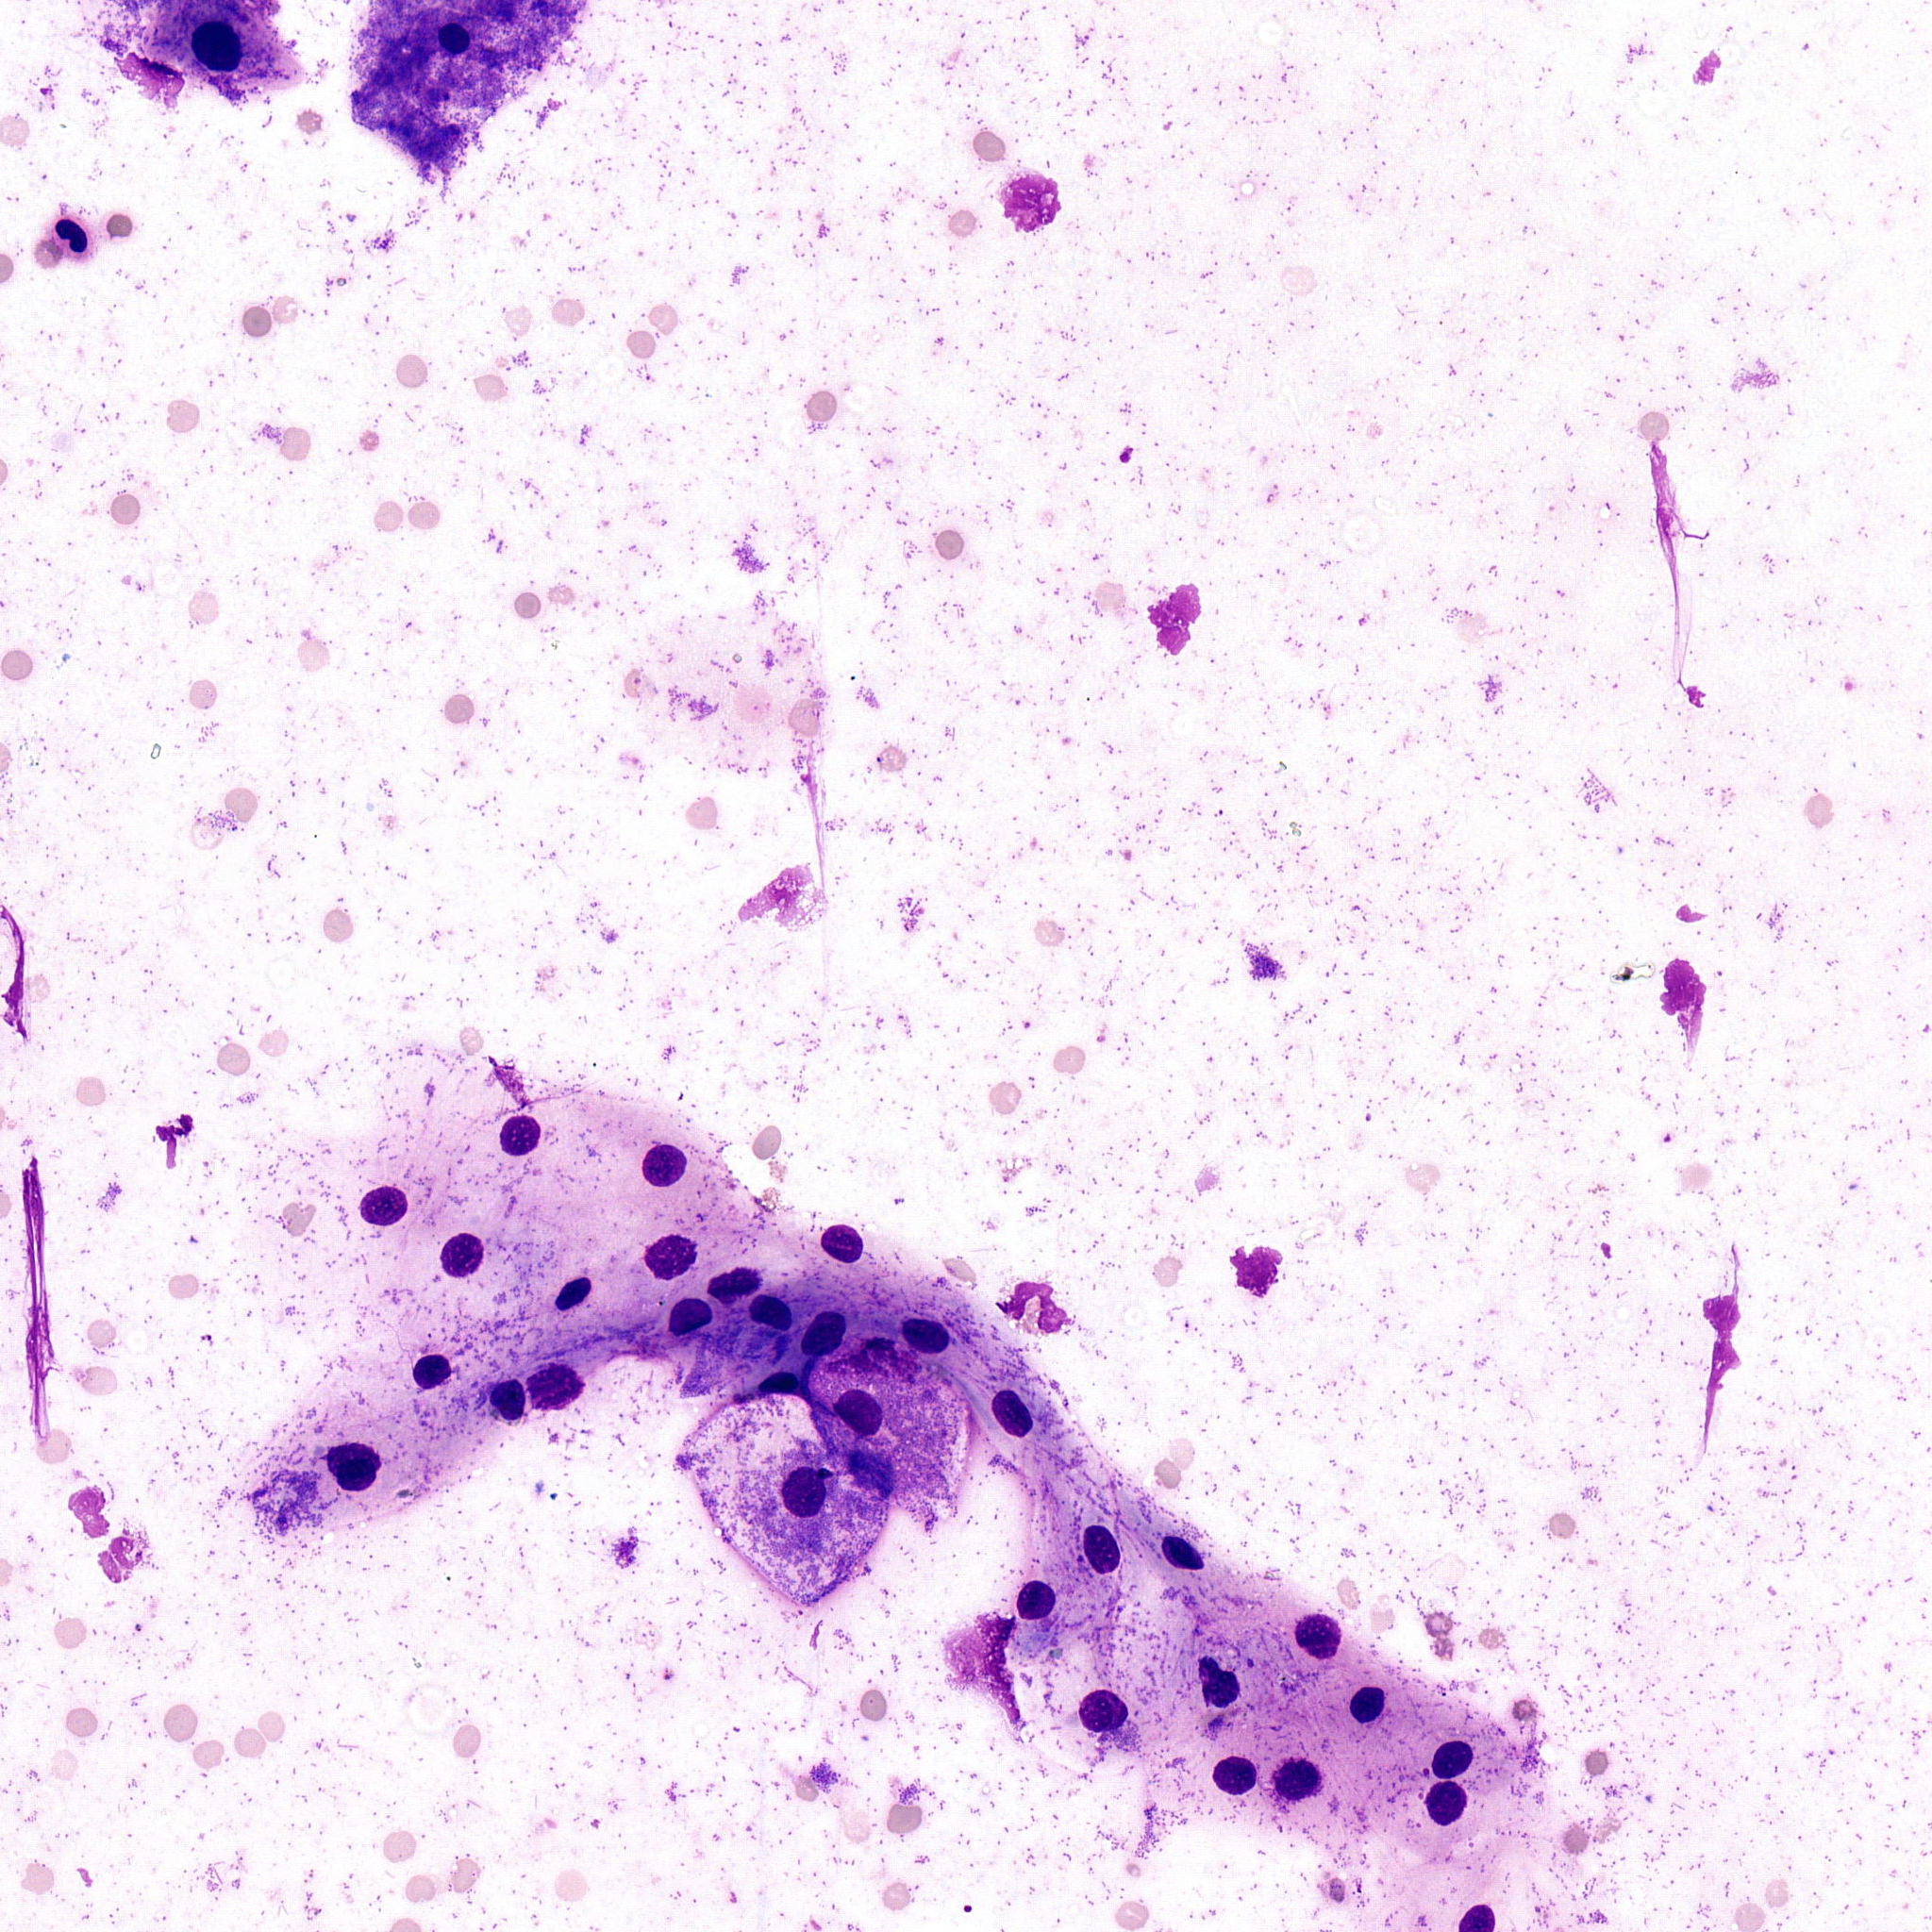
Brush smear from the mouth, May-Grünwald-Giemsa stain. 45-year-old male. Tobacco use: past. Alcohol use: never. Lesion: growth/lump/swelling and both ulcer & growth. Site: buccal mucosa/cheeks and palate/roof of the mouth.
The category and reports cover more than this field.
The sample was graded category II or III on a scale from I to IV: changes from mild to suspicious, short of a definite malignant diagnosis.
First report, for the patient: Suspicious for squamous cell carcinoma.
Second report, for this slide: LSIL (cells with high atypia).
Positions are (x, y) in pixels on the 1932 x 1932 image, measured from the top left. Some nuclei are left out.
Nuclei: (455, 38); (217, 47); (519, 1134); (664, 1165); (383, 1206); (841, 1243); (461, 1255); (670, 1257); (734, 1285); (573, 1294); (771, 1313); (690, 1317); (823, 1333); (926, 1336); (432, 1372); (508, 1401); (1012, 1413); (858, 1413); (353, 1467); (806, 1491); (1101, 1549); (1182, 1552); (1035, 1599); (1317, 1636); (1221, 1690); (1367, 1705); (1102, 1711); (1451, 1759); (1234, 1775); (1296, 1779); (1445, 1803); (1476, 1917)